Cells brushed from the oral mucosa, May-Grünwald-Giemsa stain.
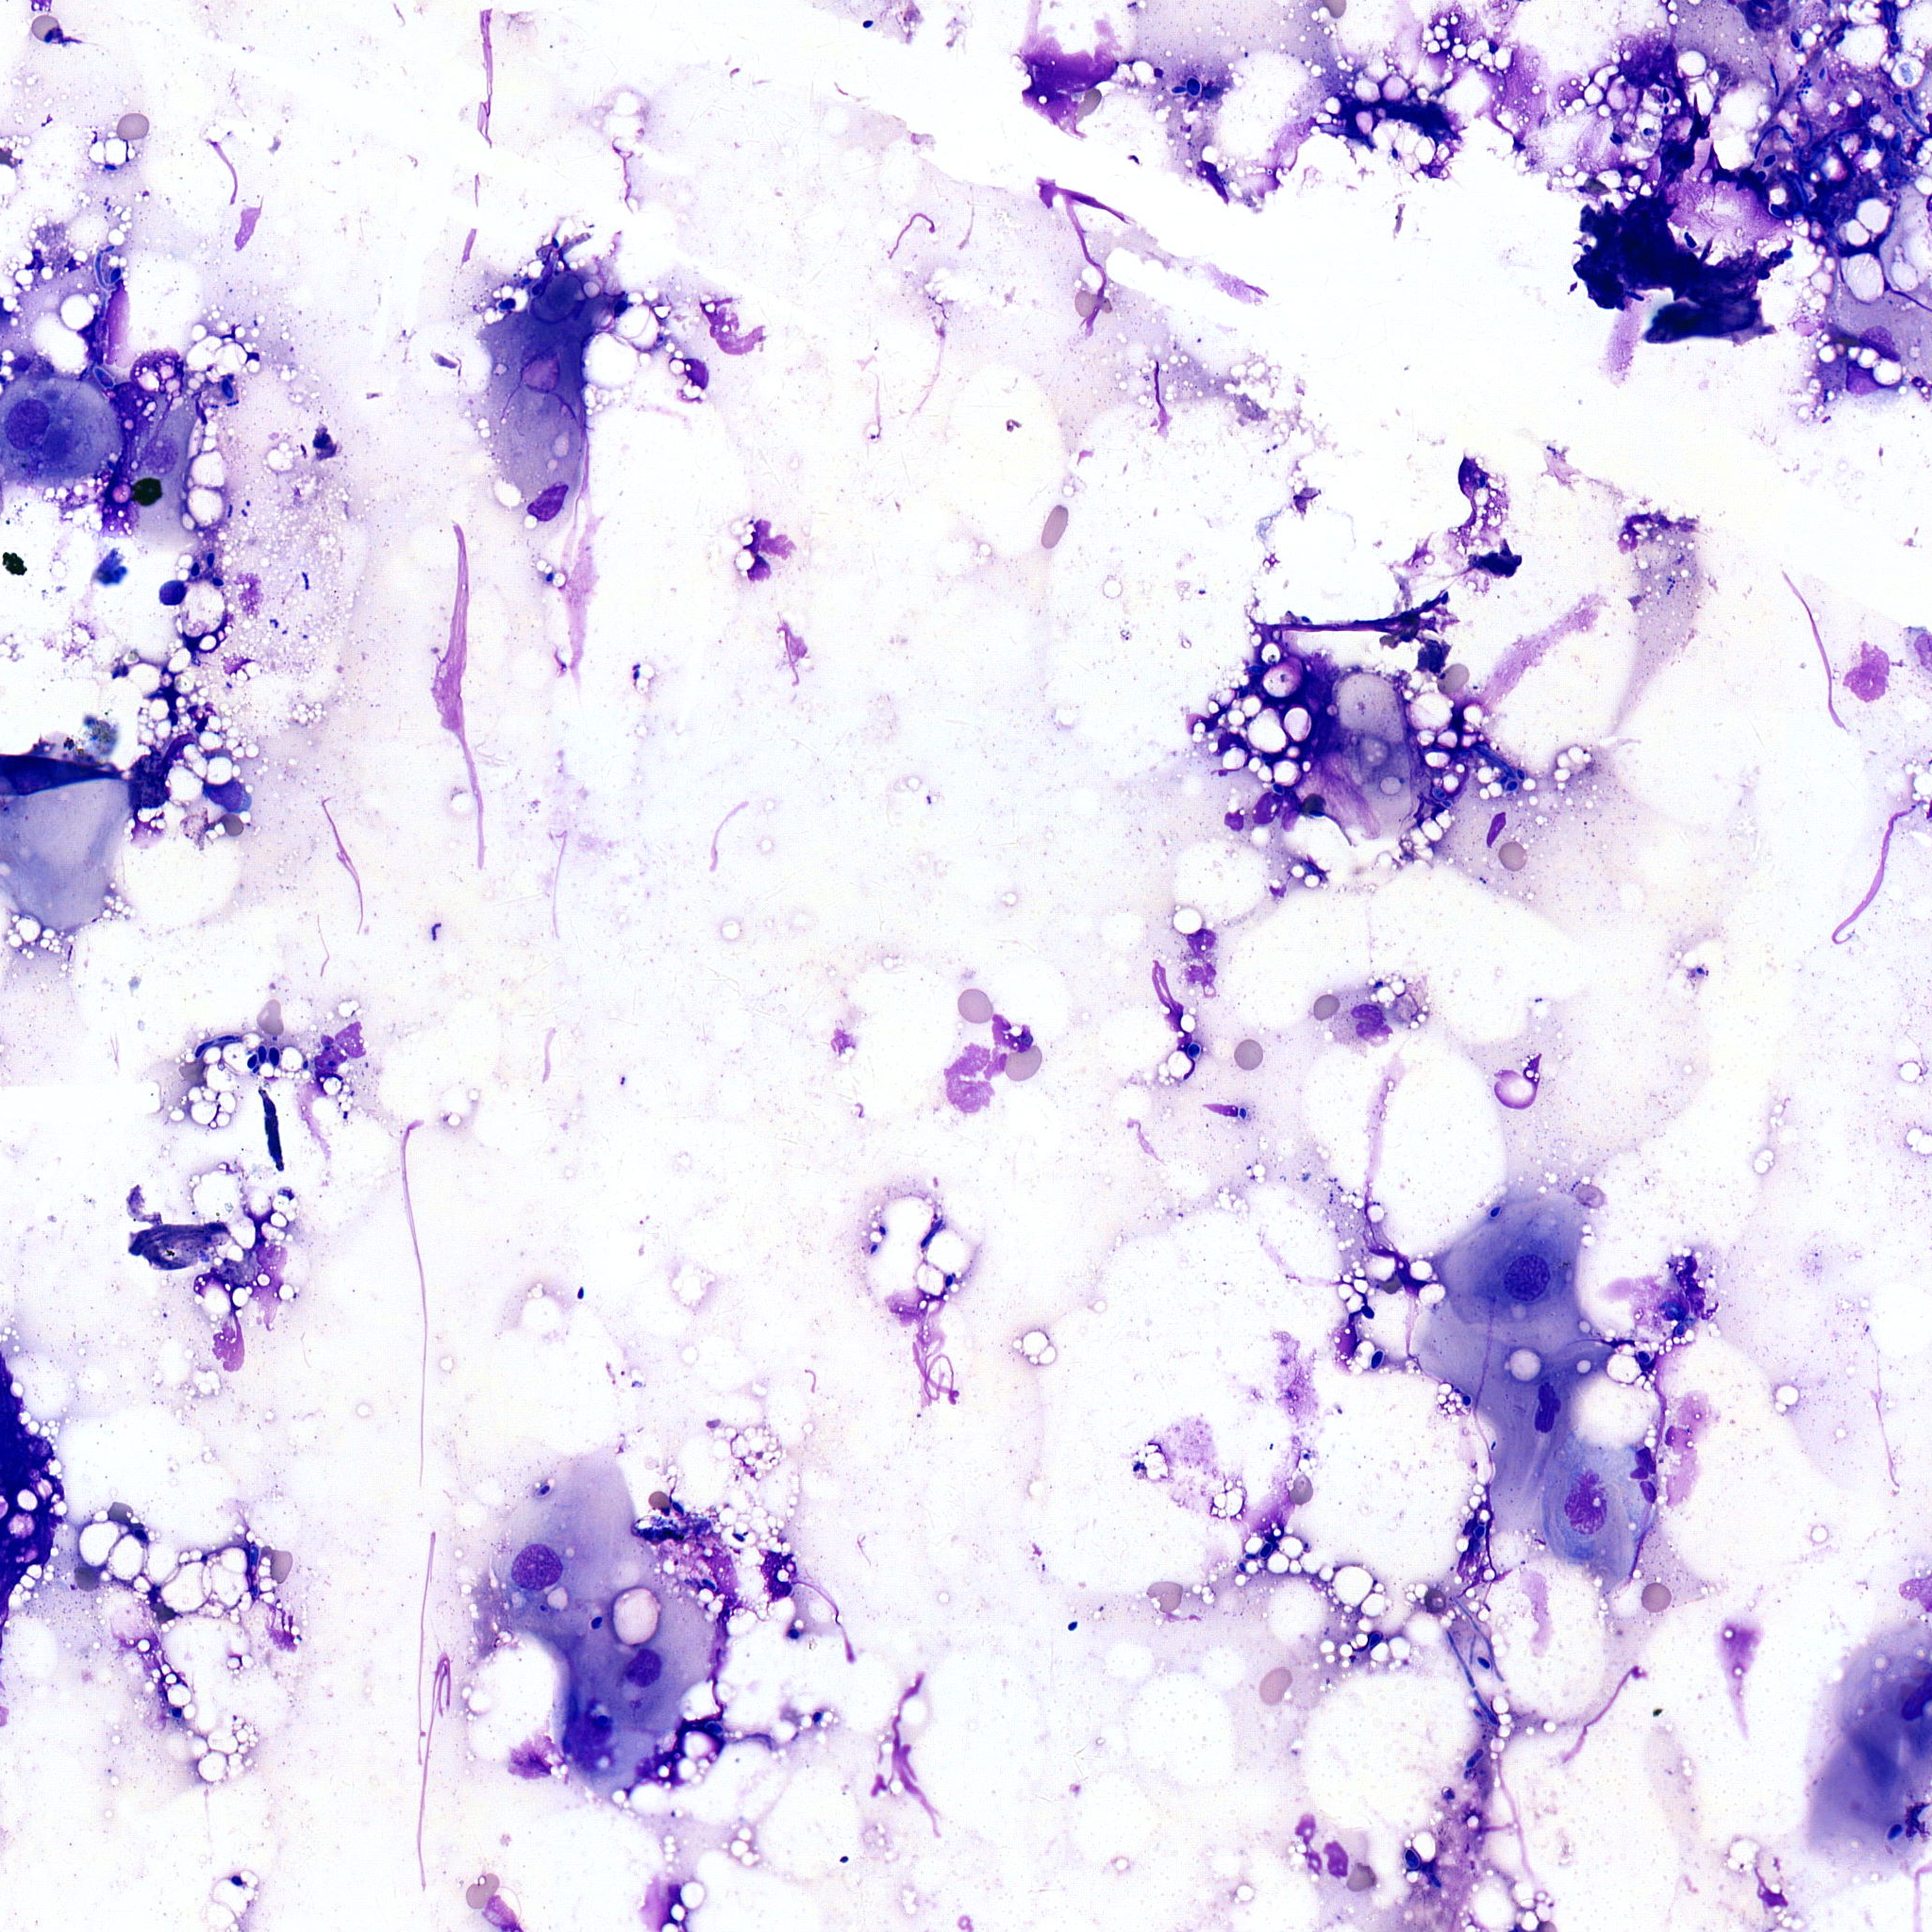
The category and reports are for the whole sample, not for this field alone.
The sample was graded category II or III on a scale from I to IV: changes from mild to suspicious, short of a definite malignant diagnosis.
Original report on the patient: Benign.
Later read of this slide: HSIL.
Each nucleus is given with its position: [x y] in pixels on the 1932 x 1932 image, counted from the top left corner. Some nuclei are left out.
Nuclei: [540 374]; [28 424]; [58 446]; [160 456]; [548 503]; [1266 808]; [1526 1278]; [1586 1505]; [536 1567]; [643 1669]; [588 1735]